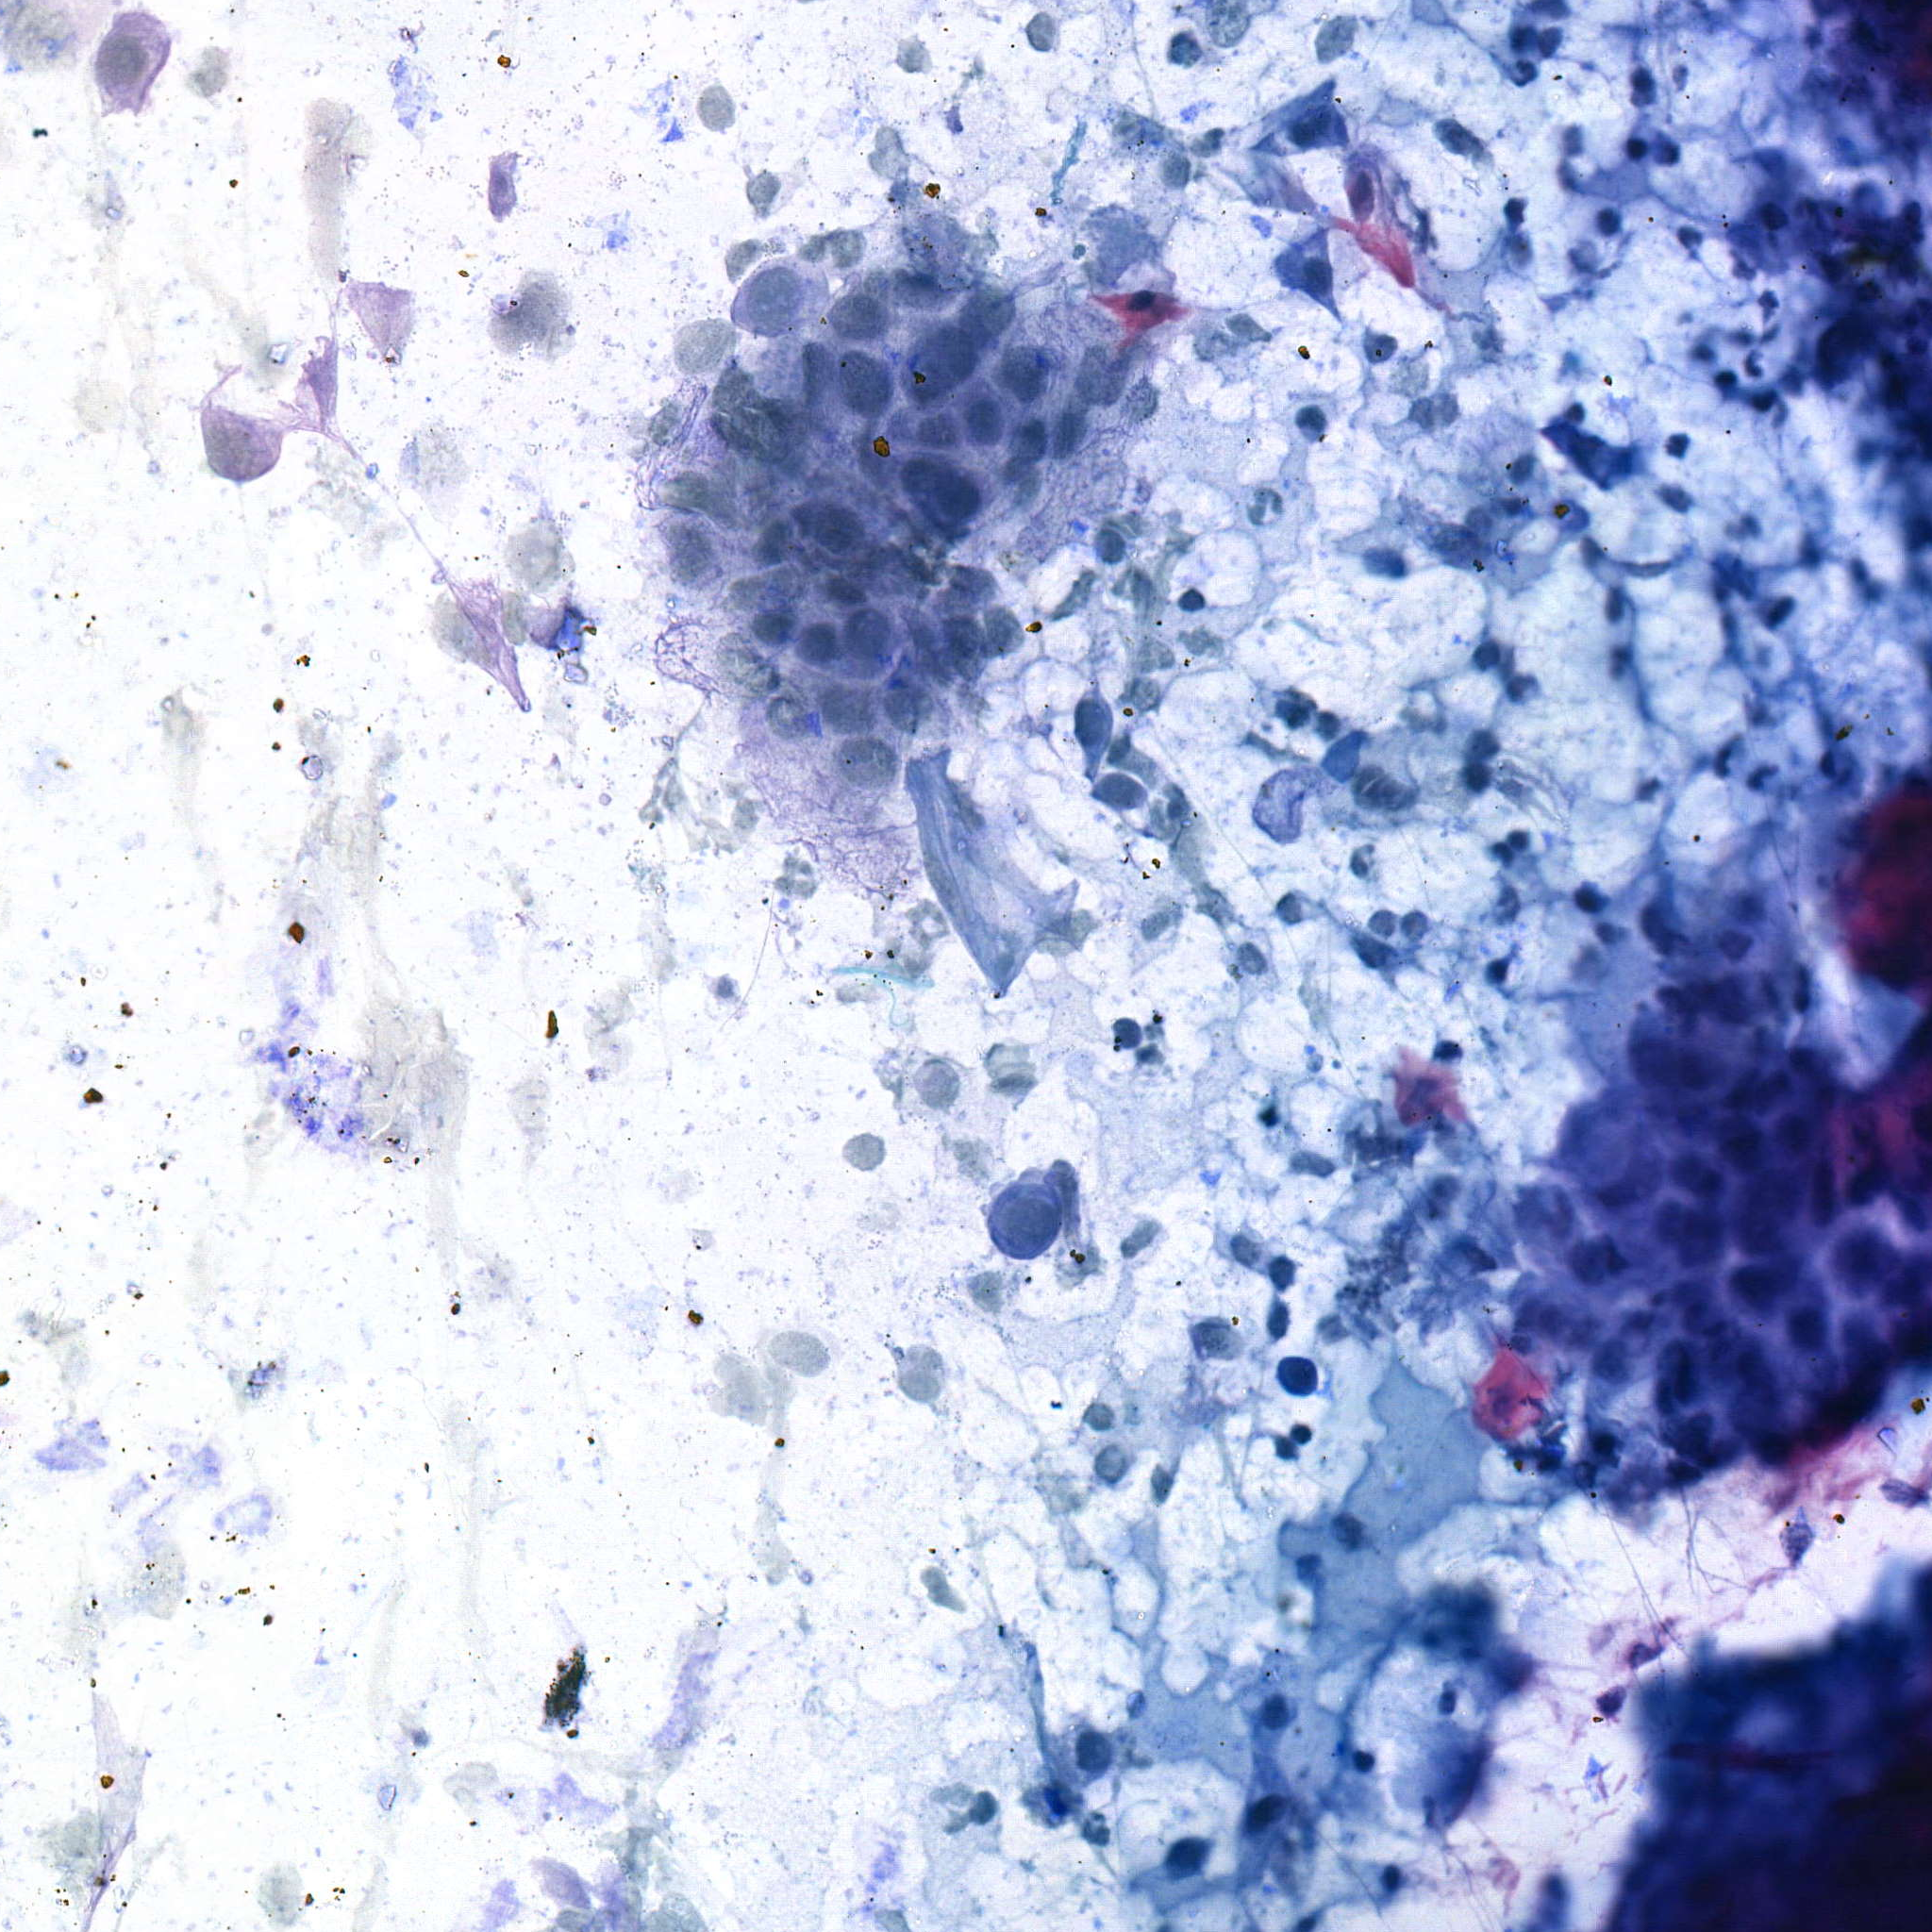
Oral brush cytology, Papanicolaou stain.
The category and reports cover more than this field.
Cytological category of the sample: IV of IV, malignant cells.
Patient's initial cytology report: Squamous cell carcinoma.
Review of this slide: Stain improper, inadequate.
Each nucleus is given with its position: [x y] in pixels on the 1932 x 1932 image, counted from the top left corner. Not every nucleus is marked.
Nuclei: [859 315]; [988 317]; [941 368]; [1028 374]; [866 384]; [986 419]; [940 431]; [1070 437]; [1025 450]; [940 493]; [825 526]; [770 542]; [771 627]; [866 633]; [909 706]; [849 707]